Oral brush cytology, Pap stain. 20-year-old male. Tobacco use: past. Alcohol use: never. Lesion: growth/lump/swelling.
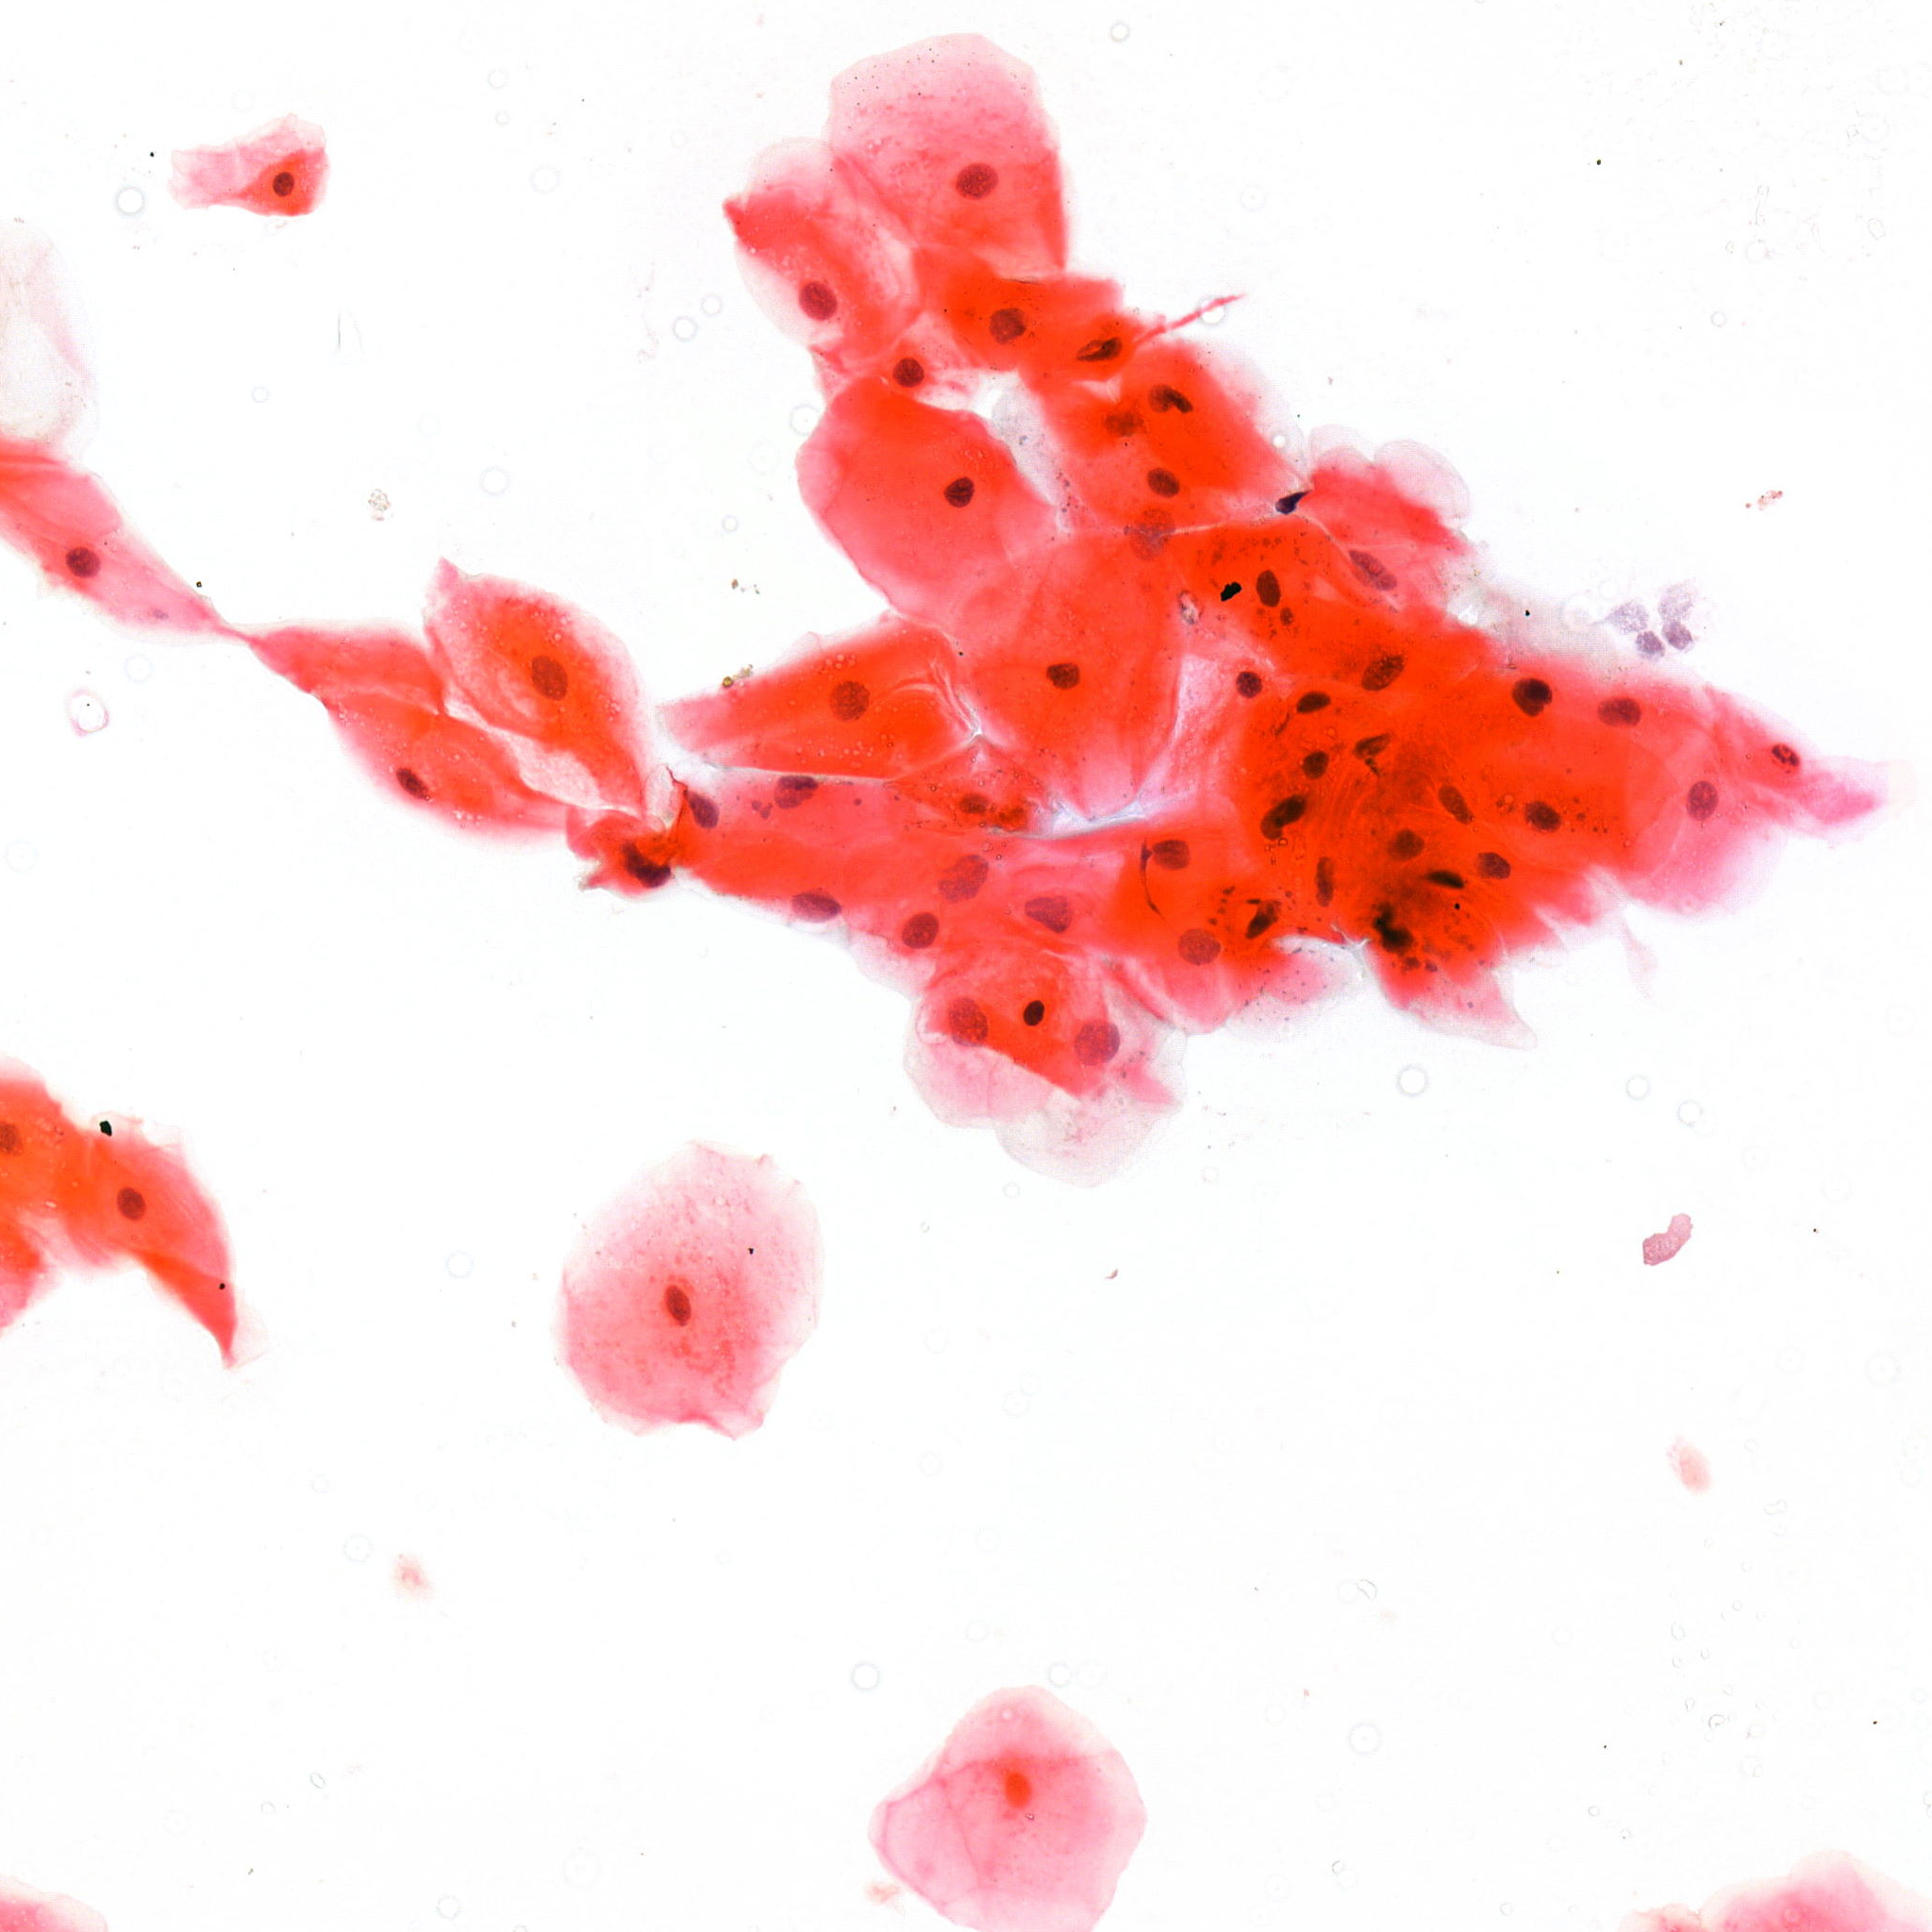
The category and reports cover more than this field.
The sample was graded category I on a scale from I to IV: normal or benign squamous epithelial cells, no cytological atypia.
First report, for the patient: Normal.
Second report, for this slide: Normal clusters.
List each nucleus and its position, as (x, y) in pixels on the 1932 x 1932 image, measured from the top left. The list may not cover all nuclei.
Nuclei: (976, 180); (283, 183); (817, 300); (1007, 325); (908, 371); (1163, 481); (958, 491); (82, 561); (1373, 570); (1269, 588); (1382, 672); (1062, 675); (548, 677); (1249, 684); (1532, 698); (849, 700); (1313, 702); (1619, 710); (1784, 754); (1316, 765); (412, 783); (793, 791); (1702, 800); (1541, 817); (1406, 846); (1170, 854); (1493, 865); (962, 877); (1048, 913); (919, 930); (1199, 946); (967, 1020); (1096, 1042); (130, 1203); (678, 1305)